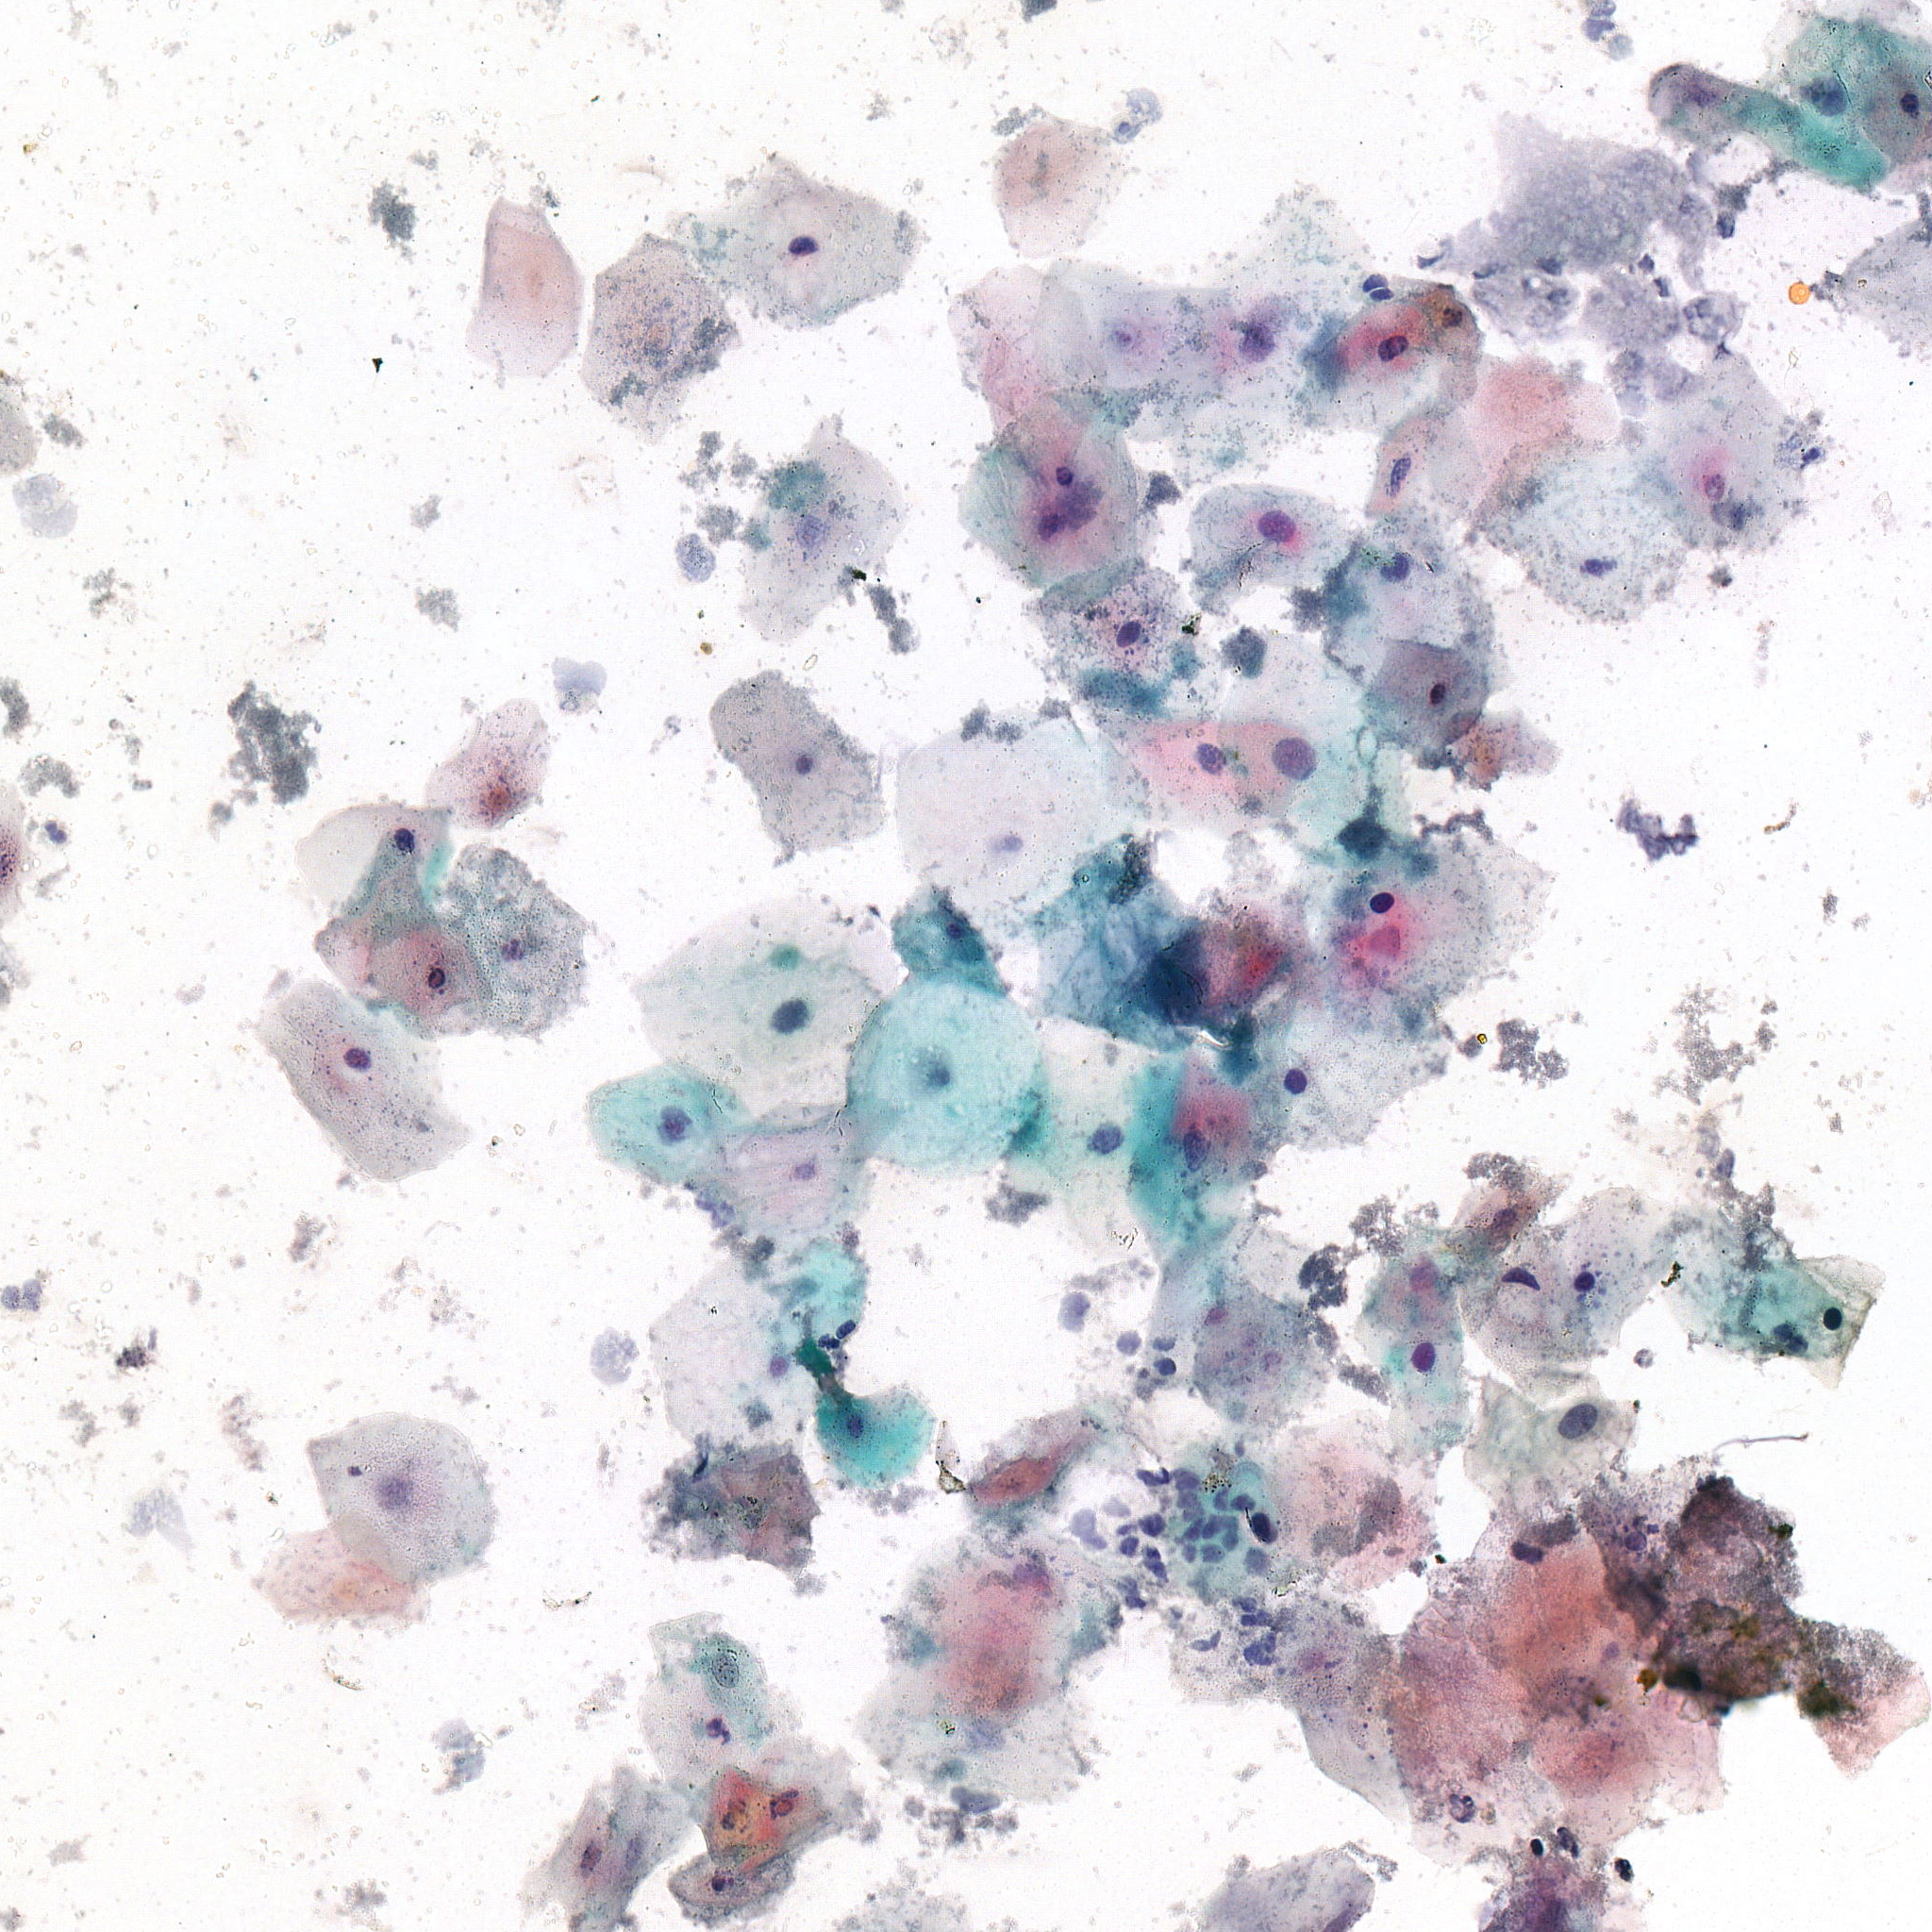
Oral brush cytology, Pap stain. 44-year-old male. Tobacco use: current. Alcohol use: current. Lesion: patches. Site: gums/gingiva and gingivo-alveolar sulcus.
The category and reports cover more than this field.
The sample was graded category I on a scale from I to IV: benign squamous cells without atypia.
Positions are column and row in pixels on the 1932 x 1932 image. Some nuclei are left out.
Nuclei: column 1824, row 96; column 1910, row 106; column 803, row 246; column 1257, row 341; column 1393, row 348; column 1400, row 476; column 1064, row 476; column 1048, row 526; column 1276, row 526; column 1598, row 569; column 1396, row 569; column 1128, row 634; column 1438, row 694; column 1211, row 759; column 1294, row 759; column 805, row 765; column 1361, row 839; column 403, row 841; column 1382, row 903; column 956, row 931; column 514, row 950; column 435, row 978; column 790, row 1018; column 358, row 1059; column 941, row 1077; column 1296, row 1082; column 677, row 1124; column 1106, row 1141; column 1196, row 1152; column 804, row 1172; column 1521, row 1280; column 1584, row 1282; column 1216, row 1317; column 1833, row 1319; column 1424, row 1357; column 779, row 1367; column 1577, row 1421; column 855, row 1426; column 391, row 1493; column 1635, row 1541; column 1526, row 1553; column 1260, row 1649; column 715, row 1726; column 784, row 1804; column 1462, row 1808; column 1567, row 1842; column 633, row 1855; column 591, row 1862; column 721, row 1884
Original report on the patient: Absence of atypical or abnormal cells.
Later read of this slide: Normal.